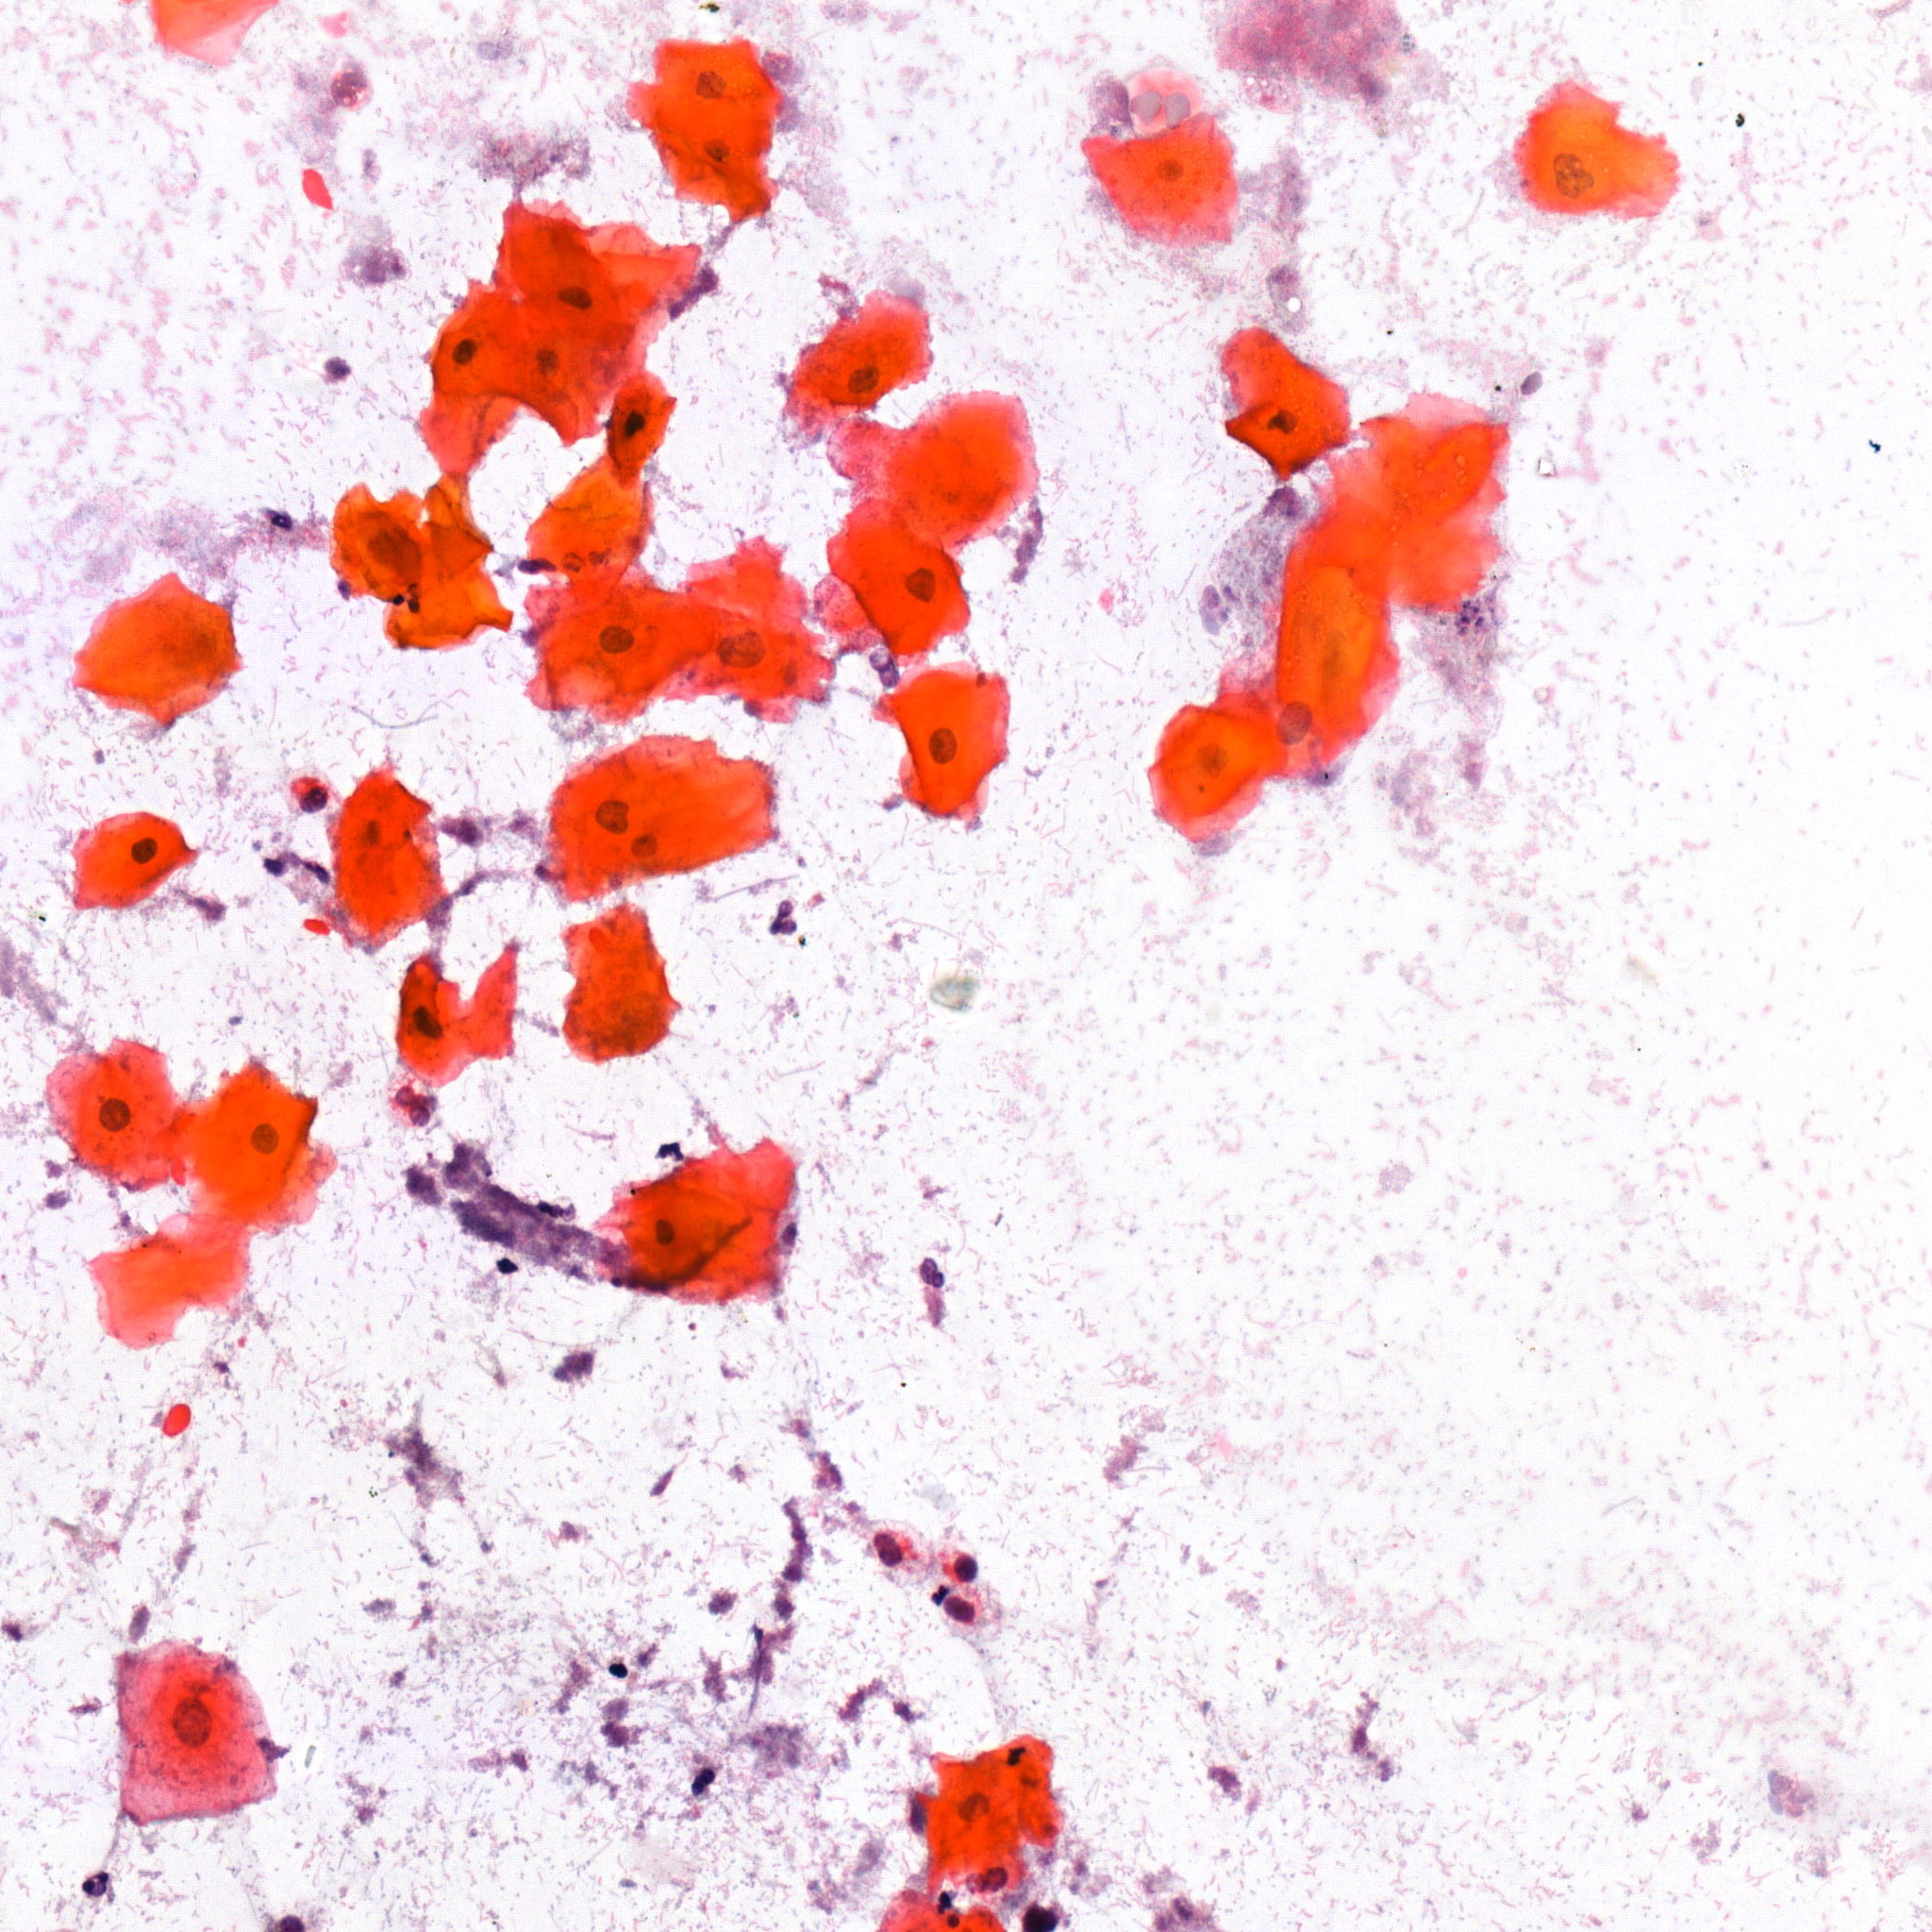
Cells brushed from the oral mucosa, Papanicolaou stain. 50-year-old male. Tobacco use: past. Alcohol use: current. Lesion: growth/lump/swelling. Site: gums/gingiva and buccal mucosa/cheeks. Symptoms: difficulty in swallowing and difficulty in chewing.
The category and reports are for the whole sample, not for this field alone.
Cytological category of the sample: I of IV, benign squamous cells without atypia.
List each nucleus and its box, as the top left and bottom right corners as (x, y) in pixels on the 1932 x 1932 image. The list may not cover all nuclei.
Nuclei: (695, 70), (727, 100); (705, 141), (729, 161); (1158, 158), (1182, 181); (1554, 155), (1594, 197); (559, 286), (594, 309); (450, 338), (477, 367); (538, 348), (559, 373); (848, 367), (881, 392); (369, 527), (423, 582); (904, 567), (935, 605); (597, 625), (636, 655); (717, 632), (767, 668); (1277, 703), (1311, 746); (926, 726), (958, 765); (1198, 746), (1230, 775); (594, 799), (628, 836); (362, 822), (381, 845); (631, 836), (657, 858); (128, 837), (157, 866); (413, 1008), (442, 1037); (99, 1098), (130, 1131); (249, 1123), (279, 1156); (657, 1221), (674, 1242); (175, 1699), (213, 1748)
Original report on the patient: Focal dense lymphocytic infiltrate with fibrosis.
Later read of this slide: Normal, cluster.